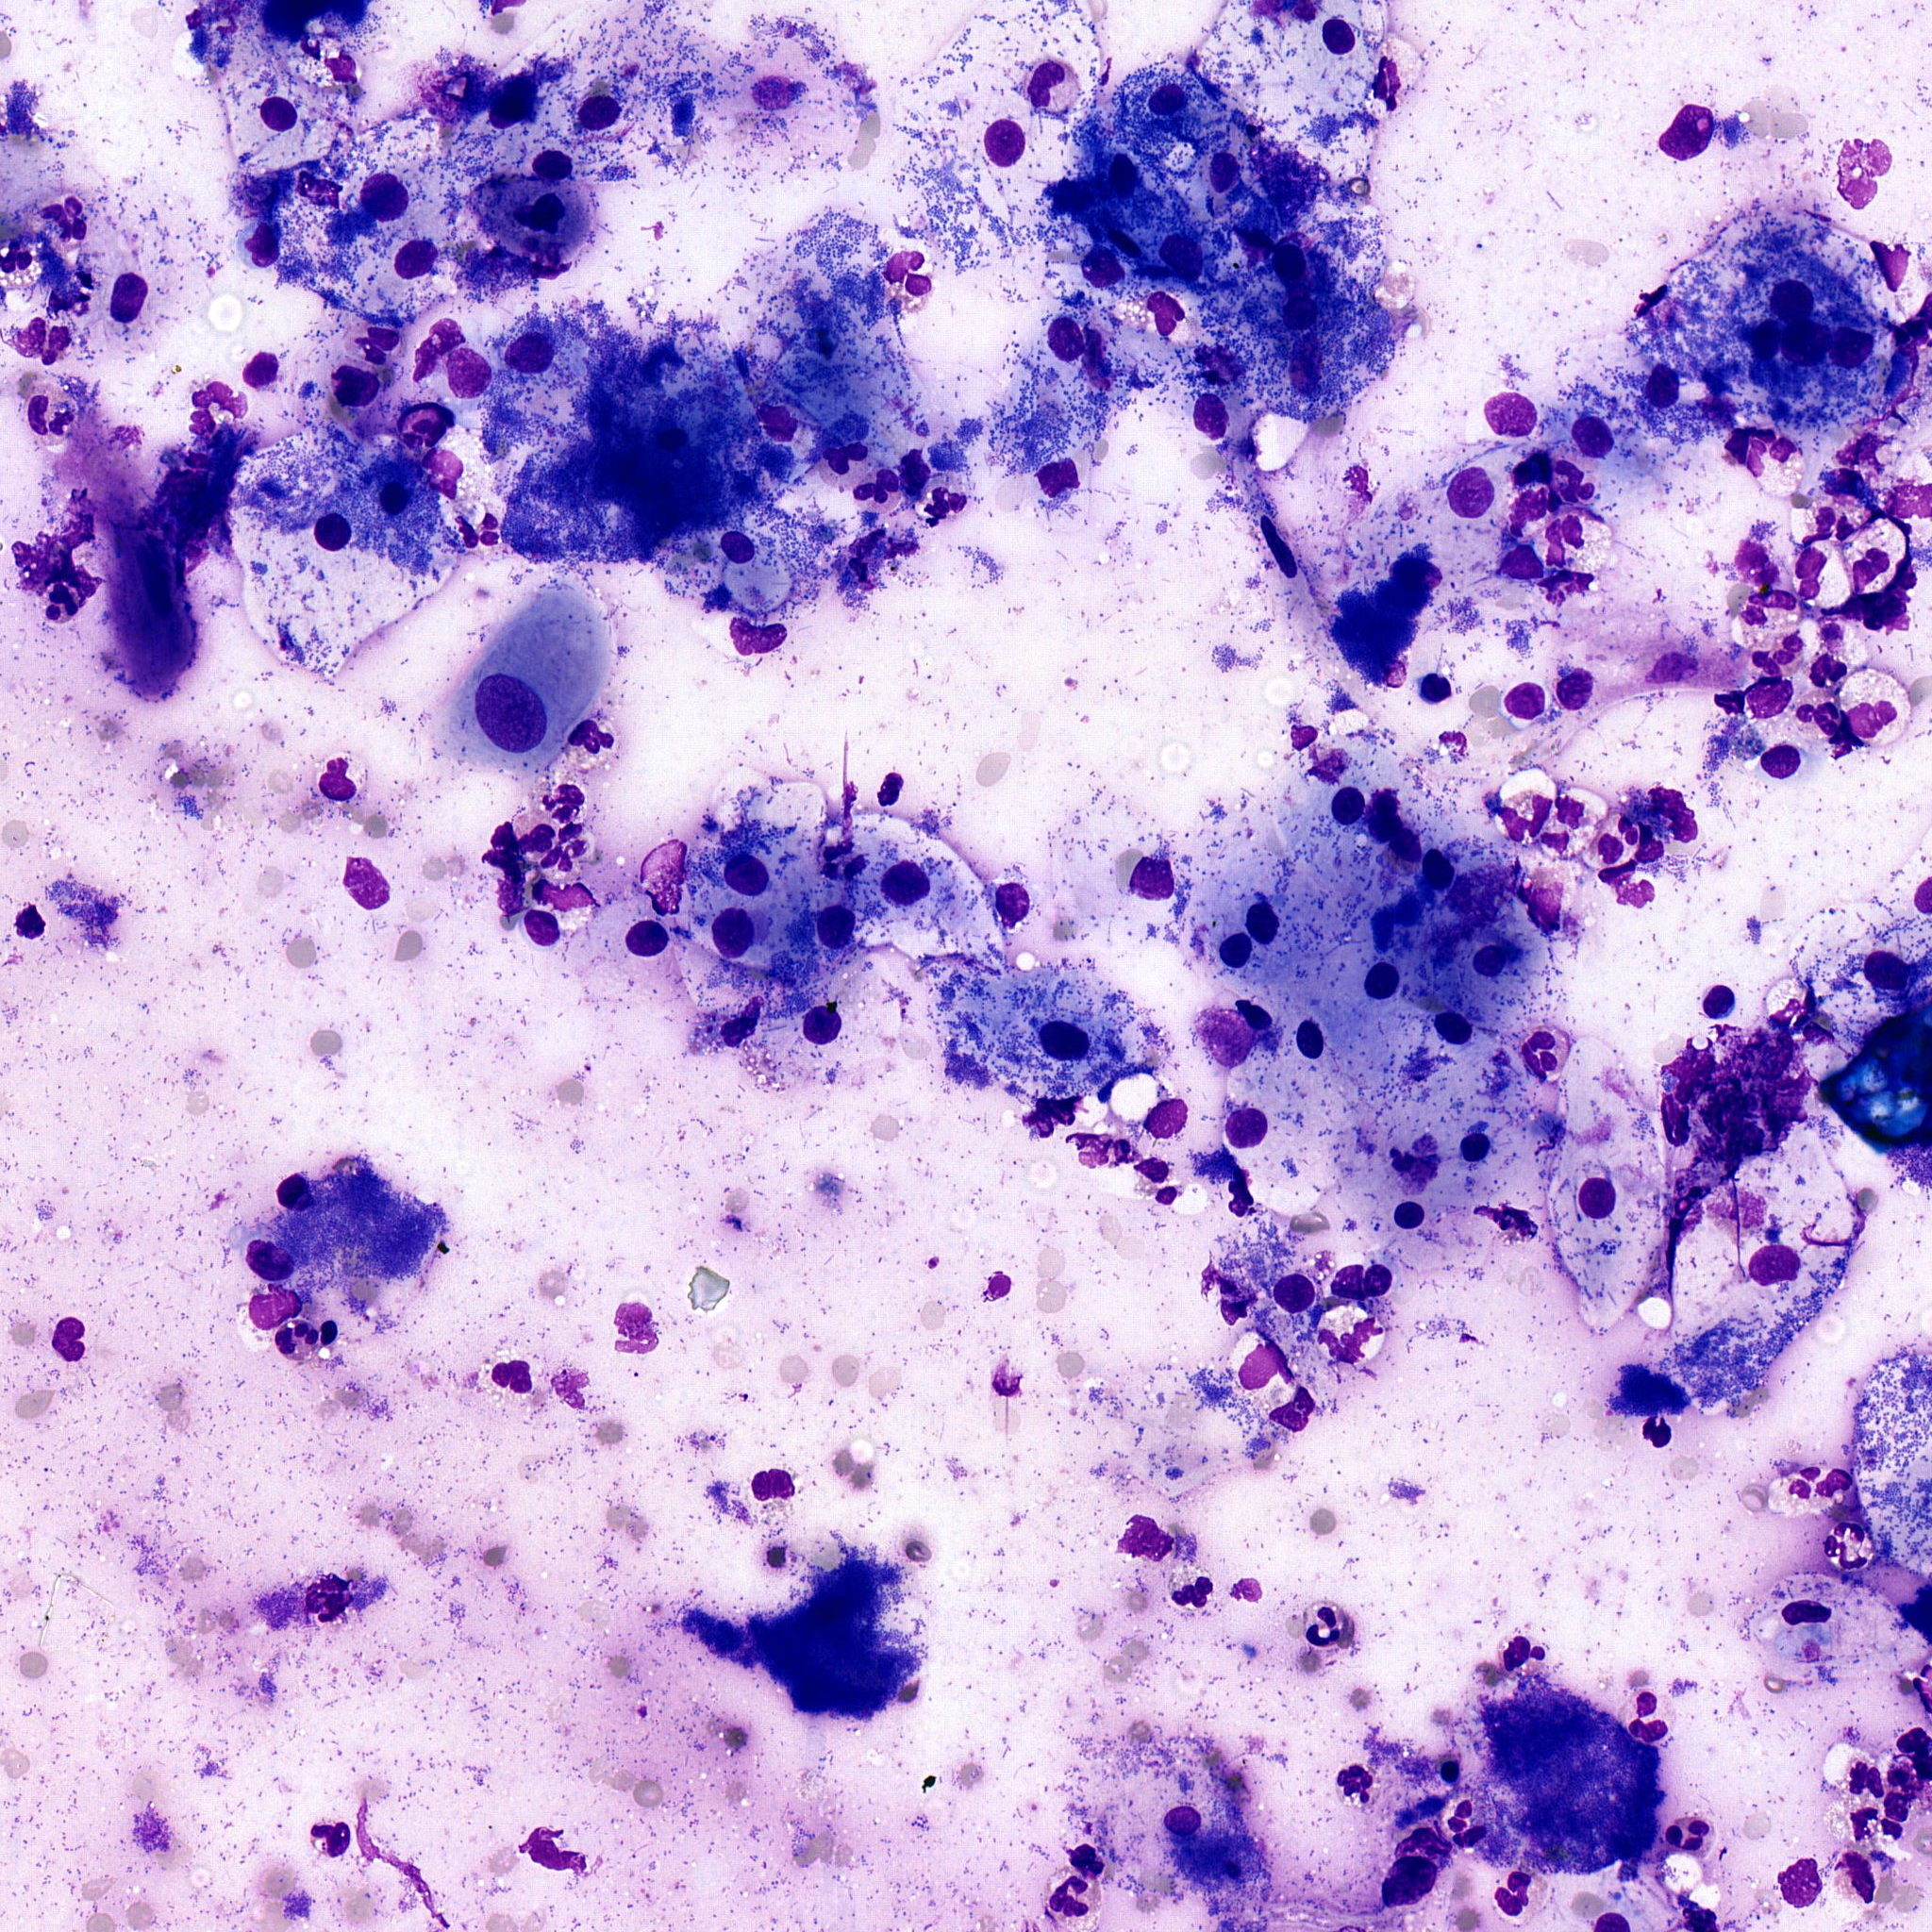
Brush smear from the mouth, MGG stain.
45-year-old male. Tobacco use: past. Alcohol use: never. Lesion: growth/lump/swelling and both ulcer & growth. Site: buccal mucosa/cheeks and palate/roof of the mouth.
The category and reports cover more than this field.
Cytological category of the sample: II or III of IV, changes from mild to suspicious, short of a definite malignant diagnosis.
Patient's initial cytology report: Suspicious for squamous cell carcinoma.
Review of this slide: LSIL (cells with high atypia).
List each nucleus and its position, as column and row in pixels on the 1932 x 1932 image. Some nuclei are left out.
Nuclei: column 1338, row 35; column 1167, row 100; column 513, row 105; column 598, row 112; column 278, row 114; column 1004, row 142; column 552, row 167; column 1225, row 170; column 1123, row 175; column 383, row 197; column 550, row 214; column 1181, row 258; column 416, row 258; column 1290, row 262; column 129, row 298; column 1792, row 299; column 1301, row 313; column 1066, row 338; column 529, row 352; column 1662, row 386; column 358, row 391; column 1592, row 437; column 673, row 439; column 1470, row 491; column 394, row 499; column 333, row 532; column 737, row 547; column 1575, row 691; column 1524, row 701; column 511, row 714; column 1348, row 806; column 1406, row 845; column 746, row 874; column 905, row 883; column 1263, row 923; column 836, row 928; column 733, row 932; column 647, row 938; column 1235, row 950; column 1490, row 961; column 1886, row 972; column 1381, row 980; column 822, row 1025; column 1453, row 1027; column 1309, row 1039; column 1065, row 1040; column 1166, row 1118; column 1247, row 1127; column 1475, row 1147; column 1597, row 1199; column 1408, row 1216; column 1774, row 1264; column 1293, row 1293; column 1182, row 1821